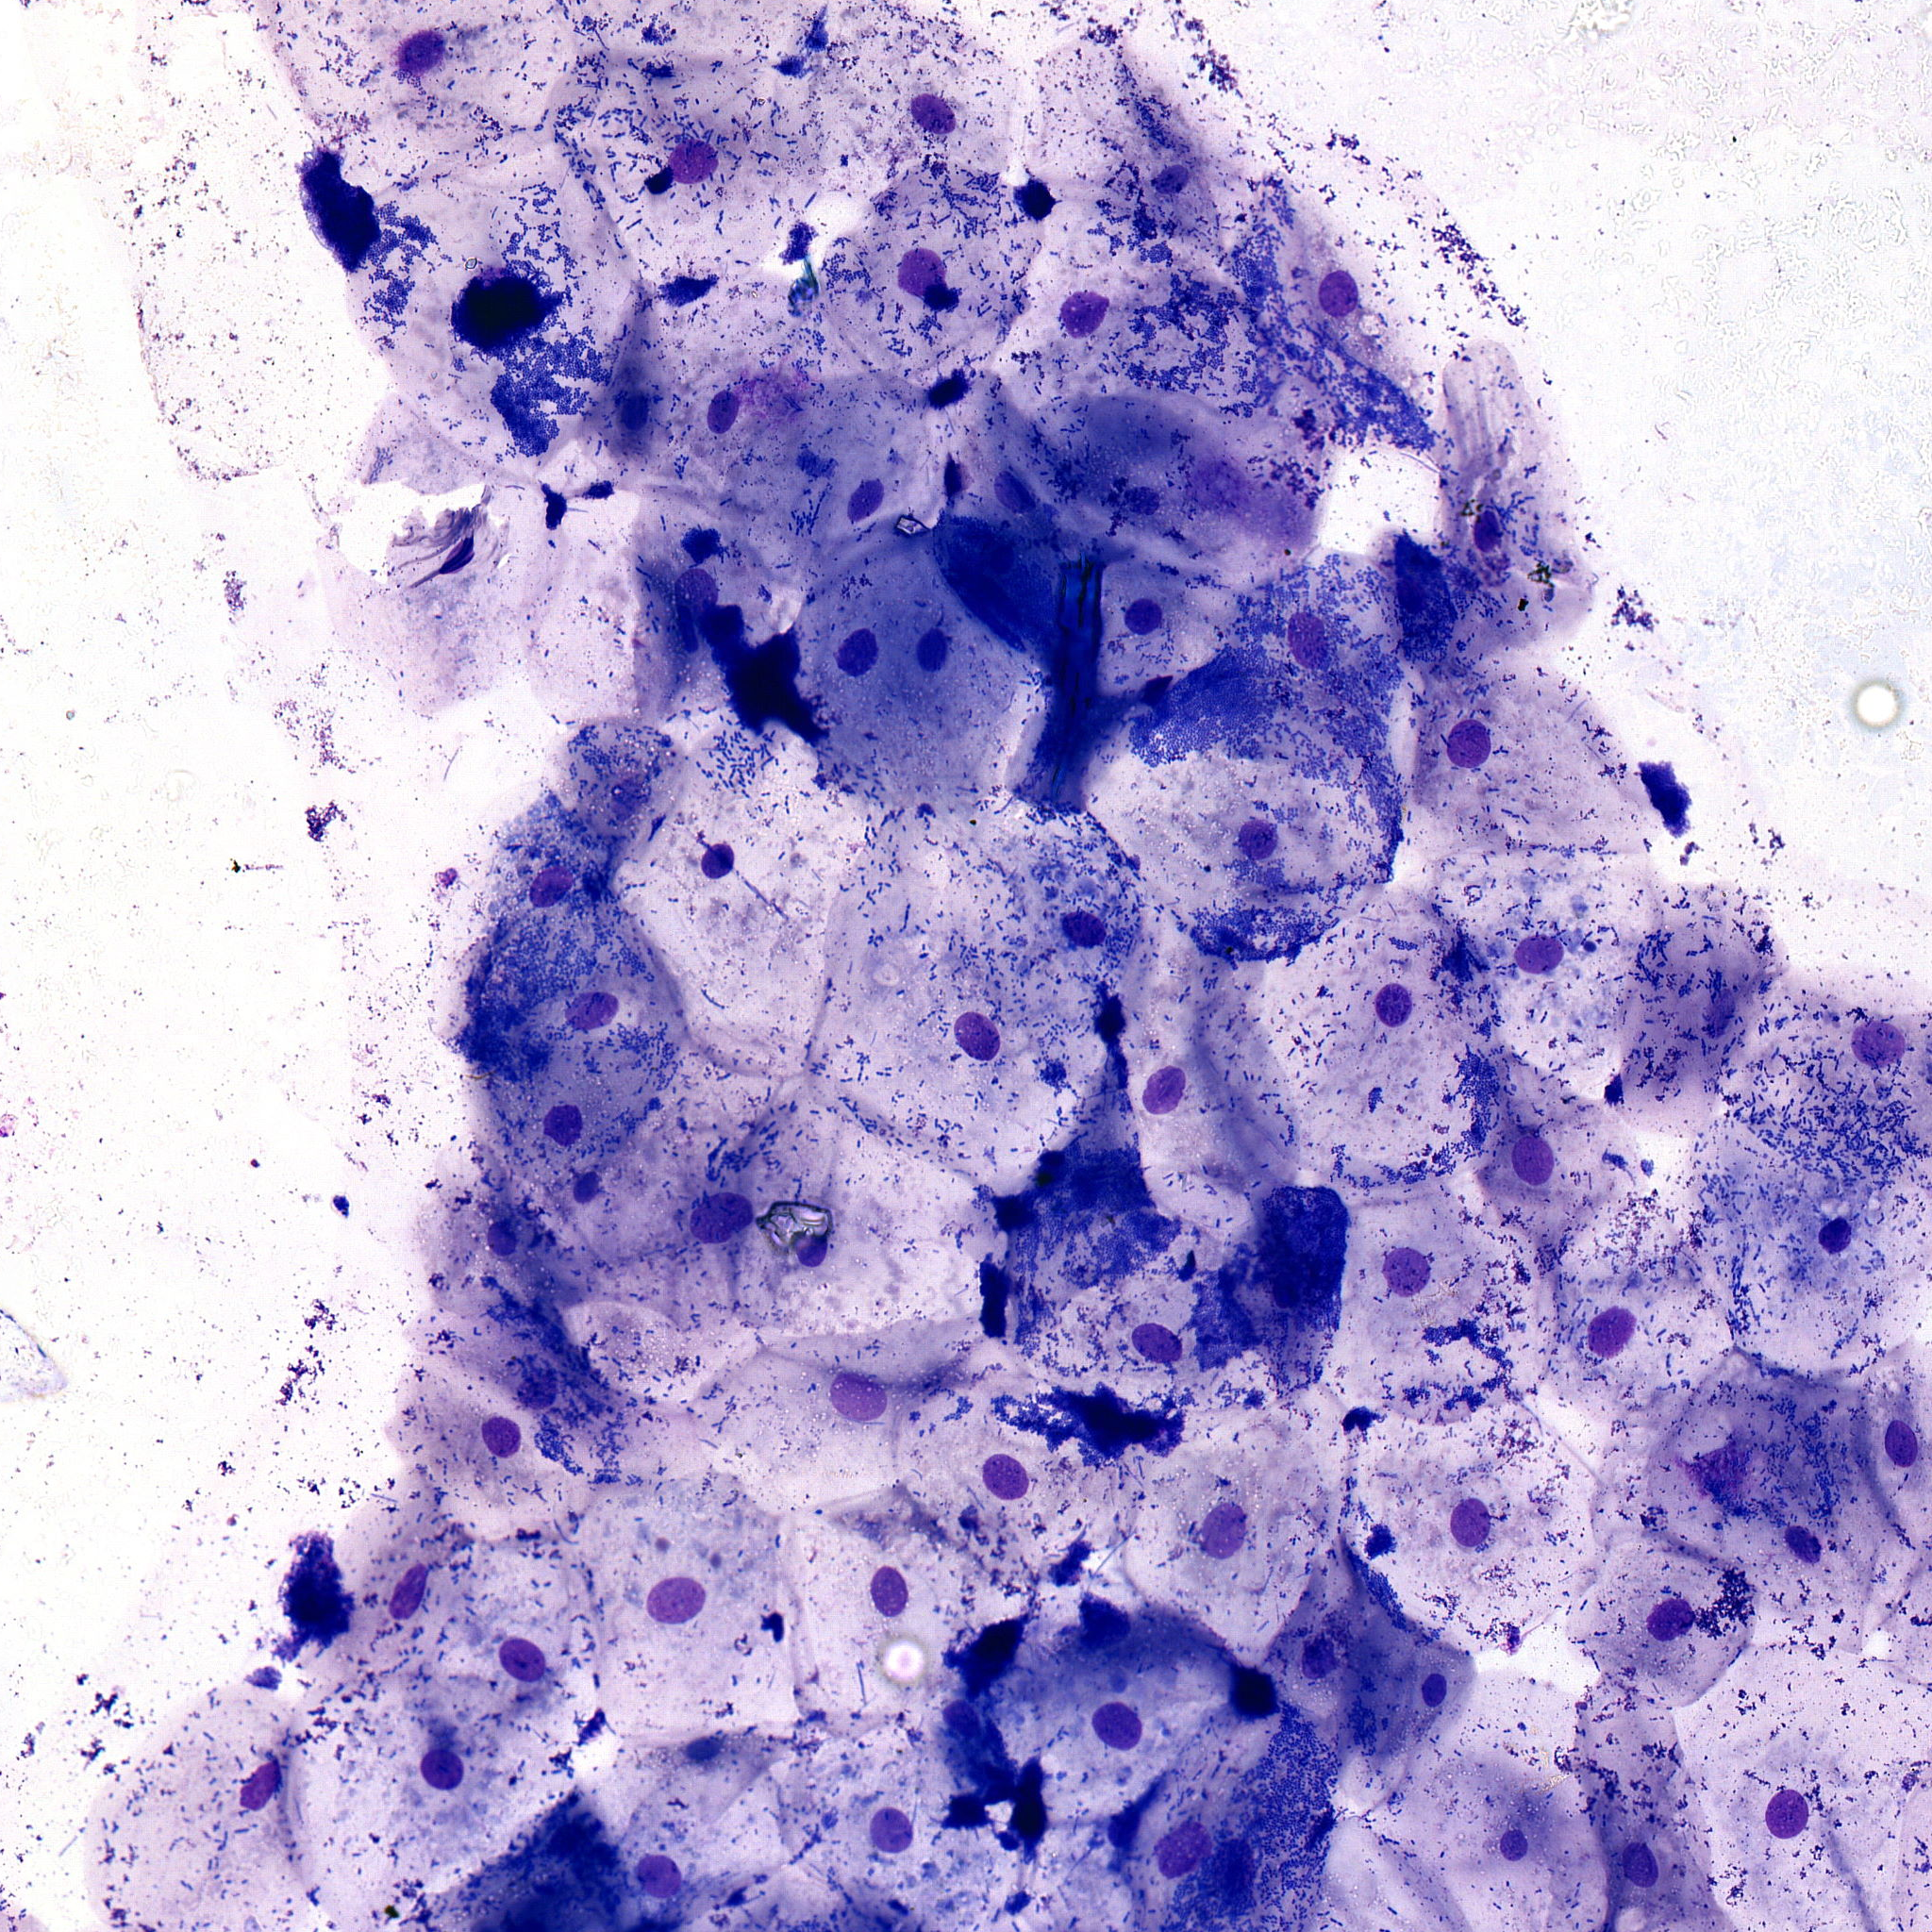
Oral brush cytology, MGG stain.
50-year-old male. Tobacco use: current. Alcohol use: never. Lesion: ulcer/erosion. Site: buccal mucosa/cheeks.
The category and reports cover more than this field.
Cytological category of the sample: I of IV, normal or benign squamous epithelial cells, no cytological atypia.
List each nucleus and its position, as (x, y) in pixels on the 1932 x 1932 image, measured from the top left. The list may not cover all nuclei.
Nuclei: (423, 55); (933, 114); (695, 162); (1170, 179); (922, 271); (1339, 294); (1085, 315); (724, 412); (865, 500); (1141, 500); (697, 590); (1142, 616); (1309, 640); (932, 650); (857, 651); (1469, 744); (1257, 840); (717, 861); (552, 887); (1083, 929); (1539, 954); (1393, 1005); (592, 1009); (976, 1036); (1879, 1043); (1164, 1090); (563, 1125); (1534, 1159); (723, 1216); (1833, 1237); (501, 1241); (1405, 1272); (1611, 1333); (1157, 1342); (858, 1397); (502, 1437); (1902, 1443); (1005, 1477); (1470, 1522); (1223, 1531); (1803, 1544); (888, 1591); (408, 1591); (677, 1600); (1671, 1620); (1320, 1658); (521, 1660); (1434, 1690); (1117, 1726); (441, 1770); (258, 1786); (1787, 1815); (891, 1830); (1514, 1846); (1185, 1849); (1640, 1865); (659, 1876)
Original report on the patient: Normal.
Later read of this slide: NILM.